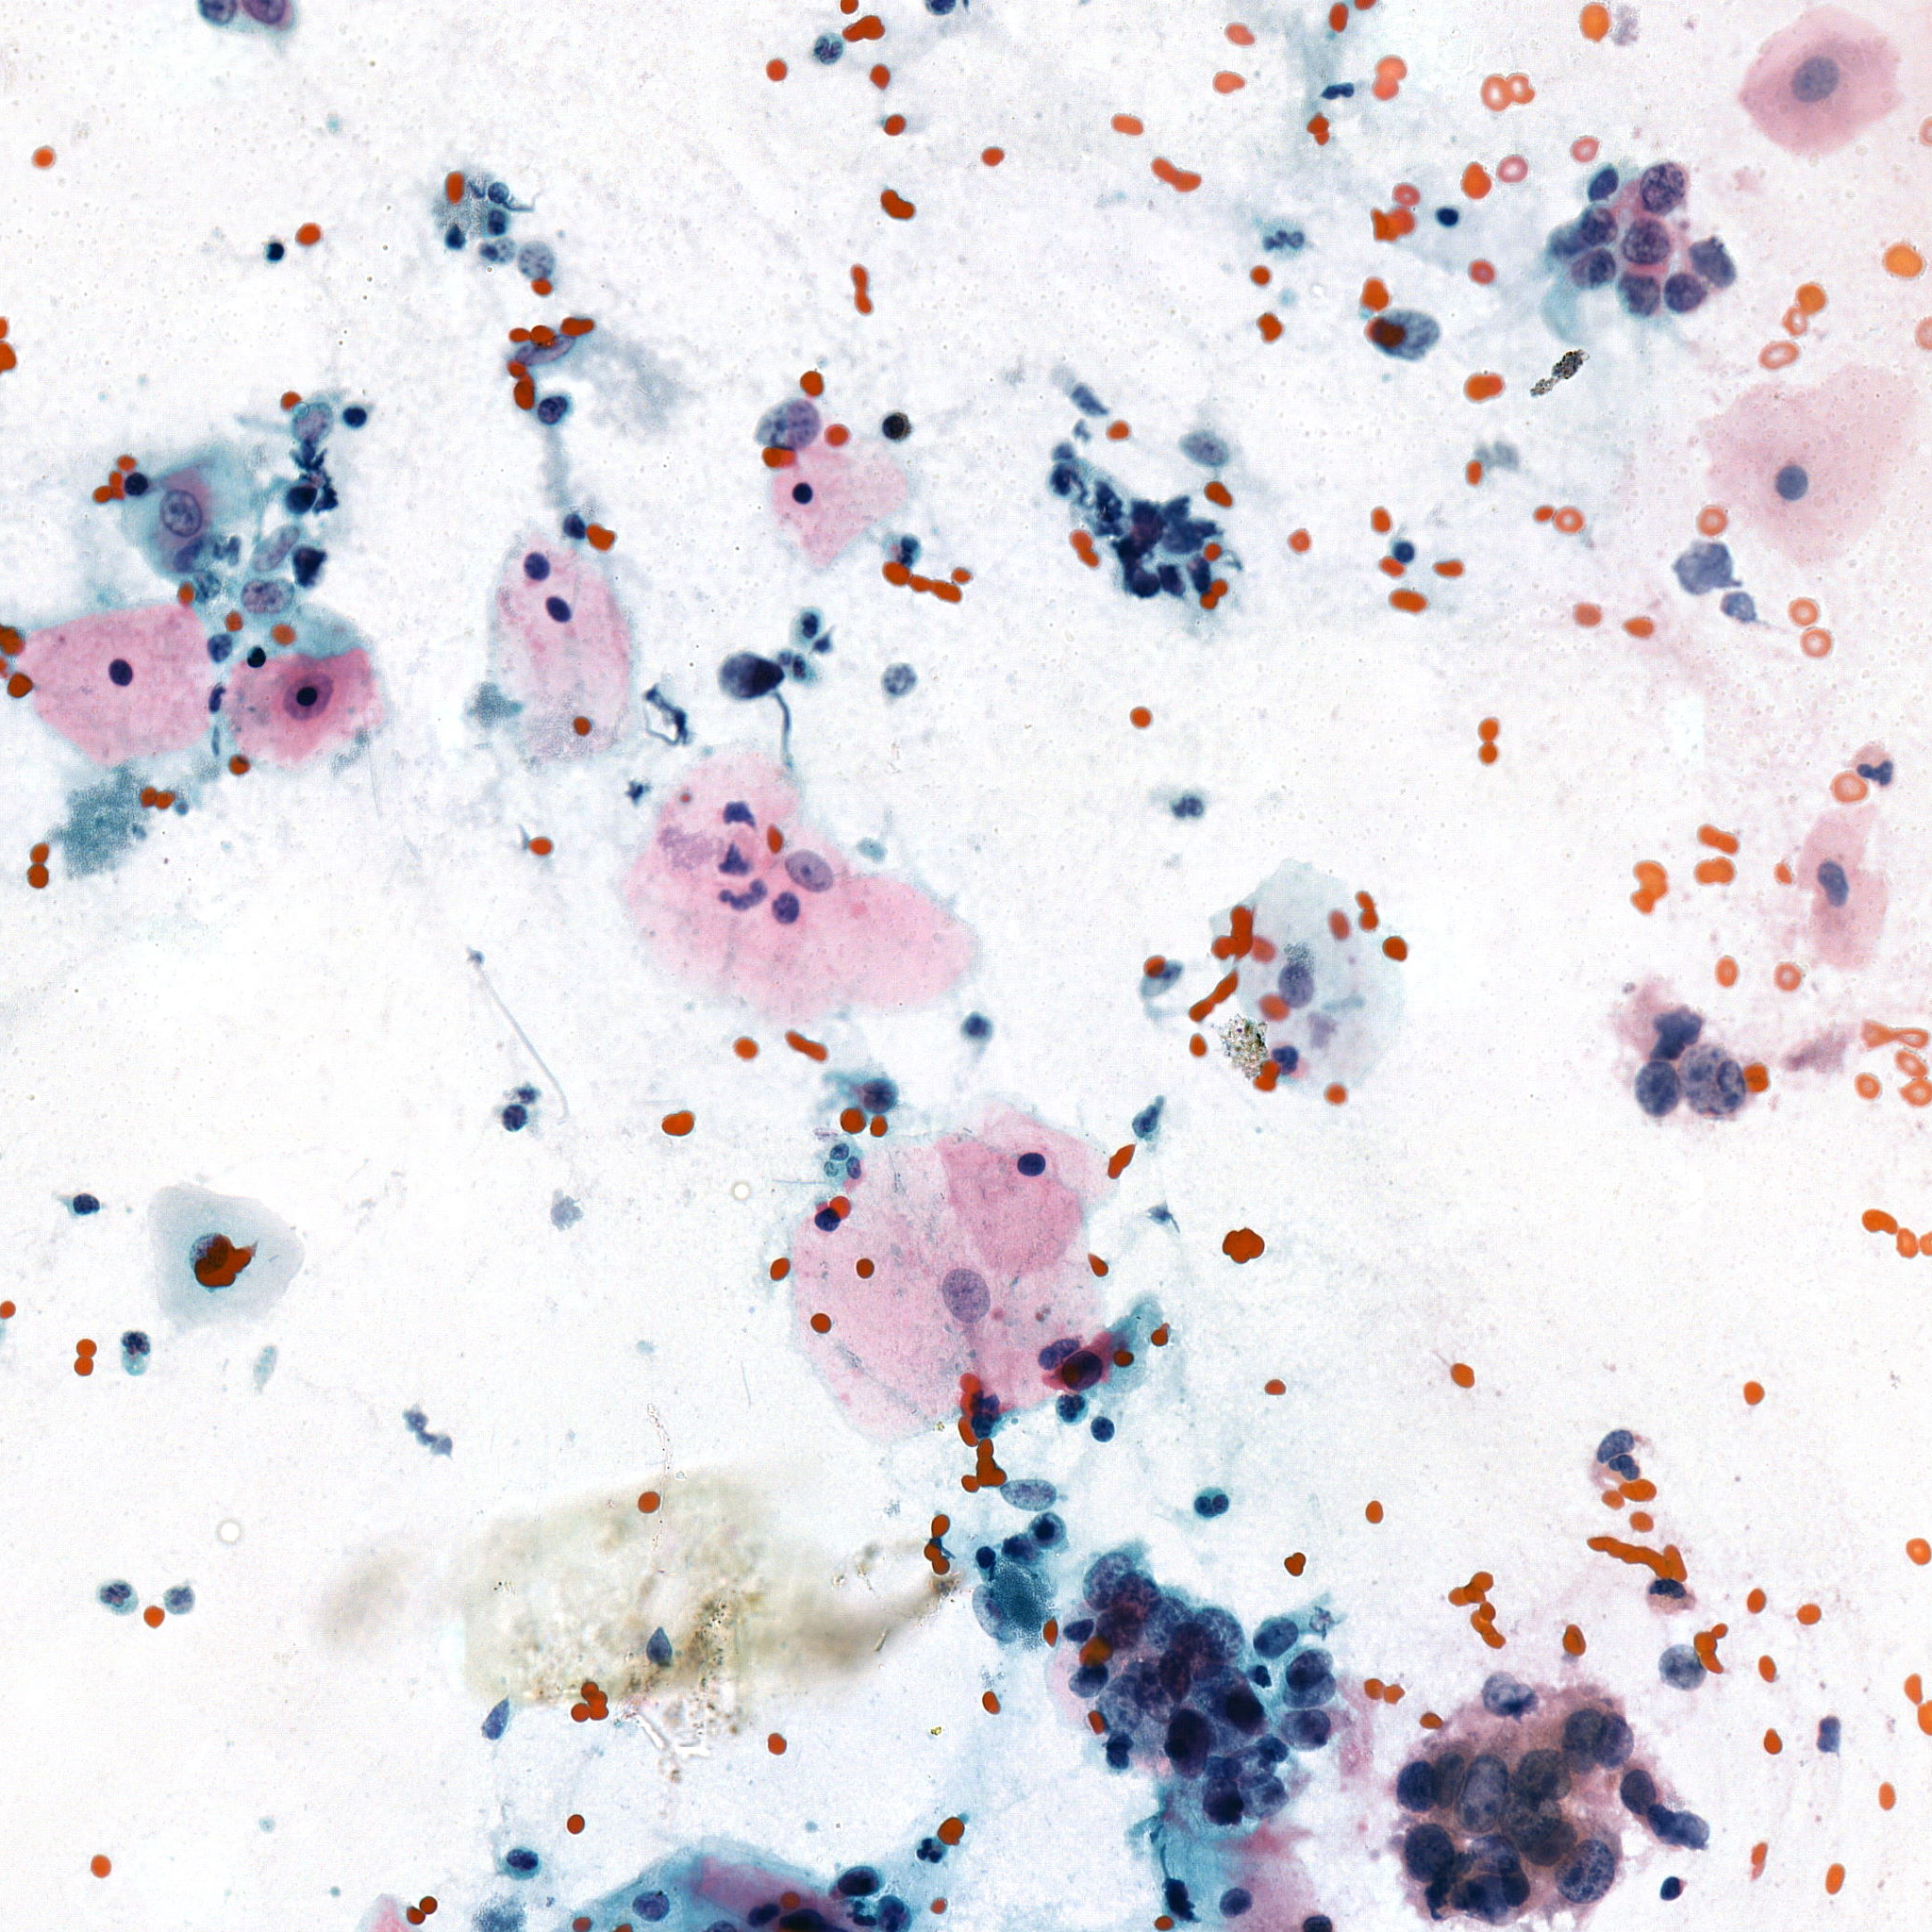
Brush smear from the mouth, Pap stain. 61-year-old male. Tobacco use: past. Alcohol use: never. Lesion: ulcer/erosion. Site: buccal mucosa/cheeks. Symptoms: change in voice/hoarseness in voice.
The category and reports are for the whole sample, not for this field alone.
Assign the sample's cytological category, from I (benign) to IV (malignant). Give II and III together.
Category II or III: mild changes up to atypical or suspicious cells, not definitely malignant.
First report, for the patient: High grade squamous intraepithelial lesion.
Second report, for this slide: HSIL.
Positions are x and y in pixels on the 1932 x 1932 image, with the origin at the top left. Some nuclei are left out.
Nuclei: x=1815, y=81; x=1663, y=189; x=1600, y=225; x=1646, y=240; x=1570, y=244; x=1713, y=263; x=1593, y=269; x=1684, y=291; x=1641, y=294; x=788, y=423; x=313, y=424; x=1792, y=483; x=180, y=513; x=275, y=548; x=263, y=598; x=558, y=608; x=120, y=672; x=307, y=696; x=810, y=871; x=1833, y=885; x=1297, y=986; x=1702, y=1082; x=1731, y=1084; x=1658, y=1090; x=1032, y=1164; x=966, y=1296; x=1028, y=1494; x=1109, y=1581; x=1137, y=1595; x=1119, y=1631; x=1275, y=1639; x=1201, y=1652; x=1308, y=1670; x=1174, y=1675; x=1088, y=1682; x=1143, y=1685; x=1243, y=1713; x=1307, y=1730; x=1582, y=1741; x=1616, y=1741; x=1189, y=1743; x=1542, y=1774; x=1450, y=1781; x=1416, y=1788; x=1637, y=1792; x=1483, y=1794; x=1266, y=1798; x=1532, y=1817; x=1550, y=1843; x=1427, y=1852; x=1587, y=1872; x=1514, y=1881; x=1237, y=1903; x=651, y=1906; x=894, y=1914